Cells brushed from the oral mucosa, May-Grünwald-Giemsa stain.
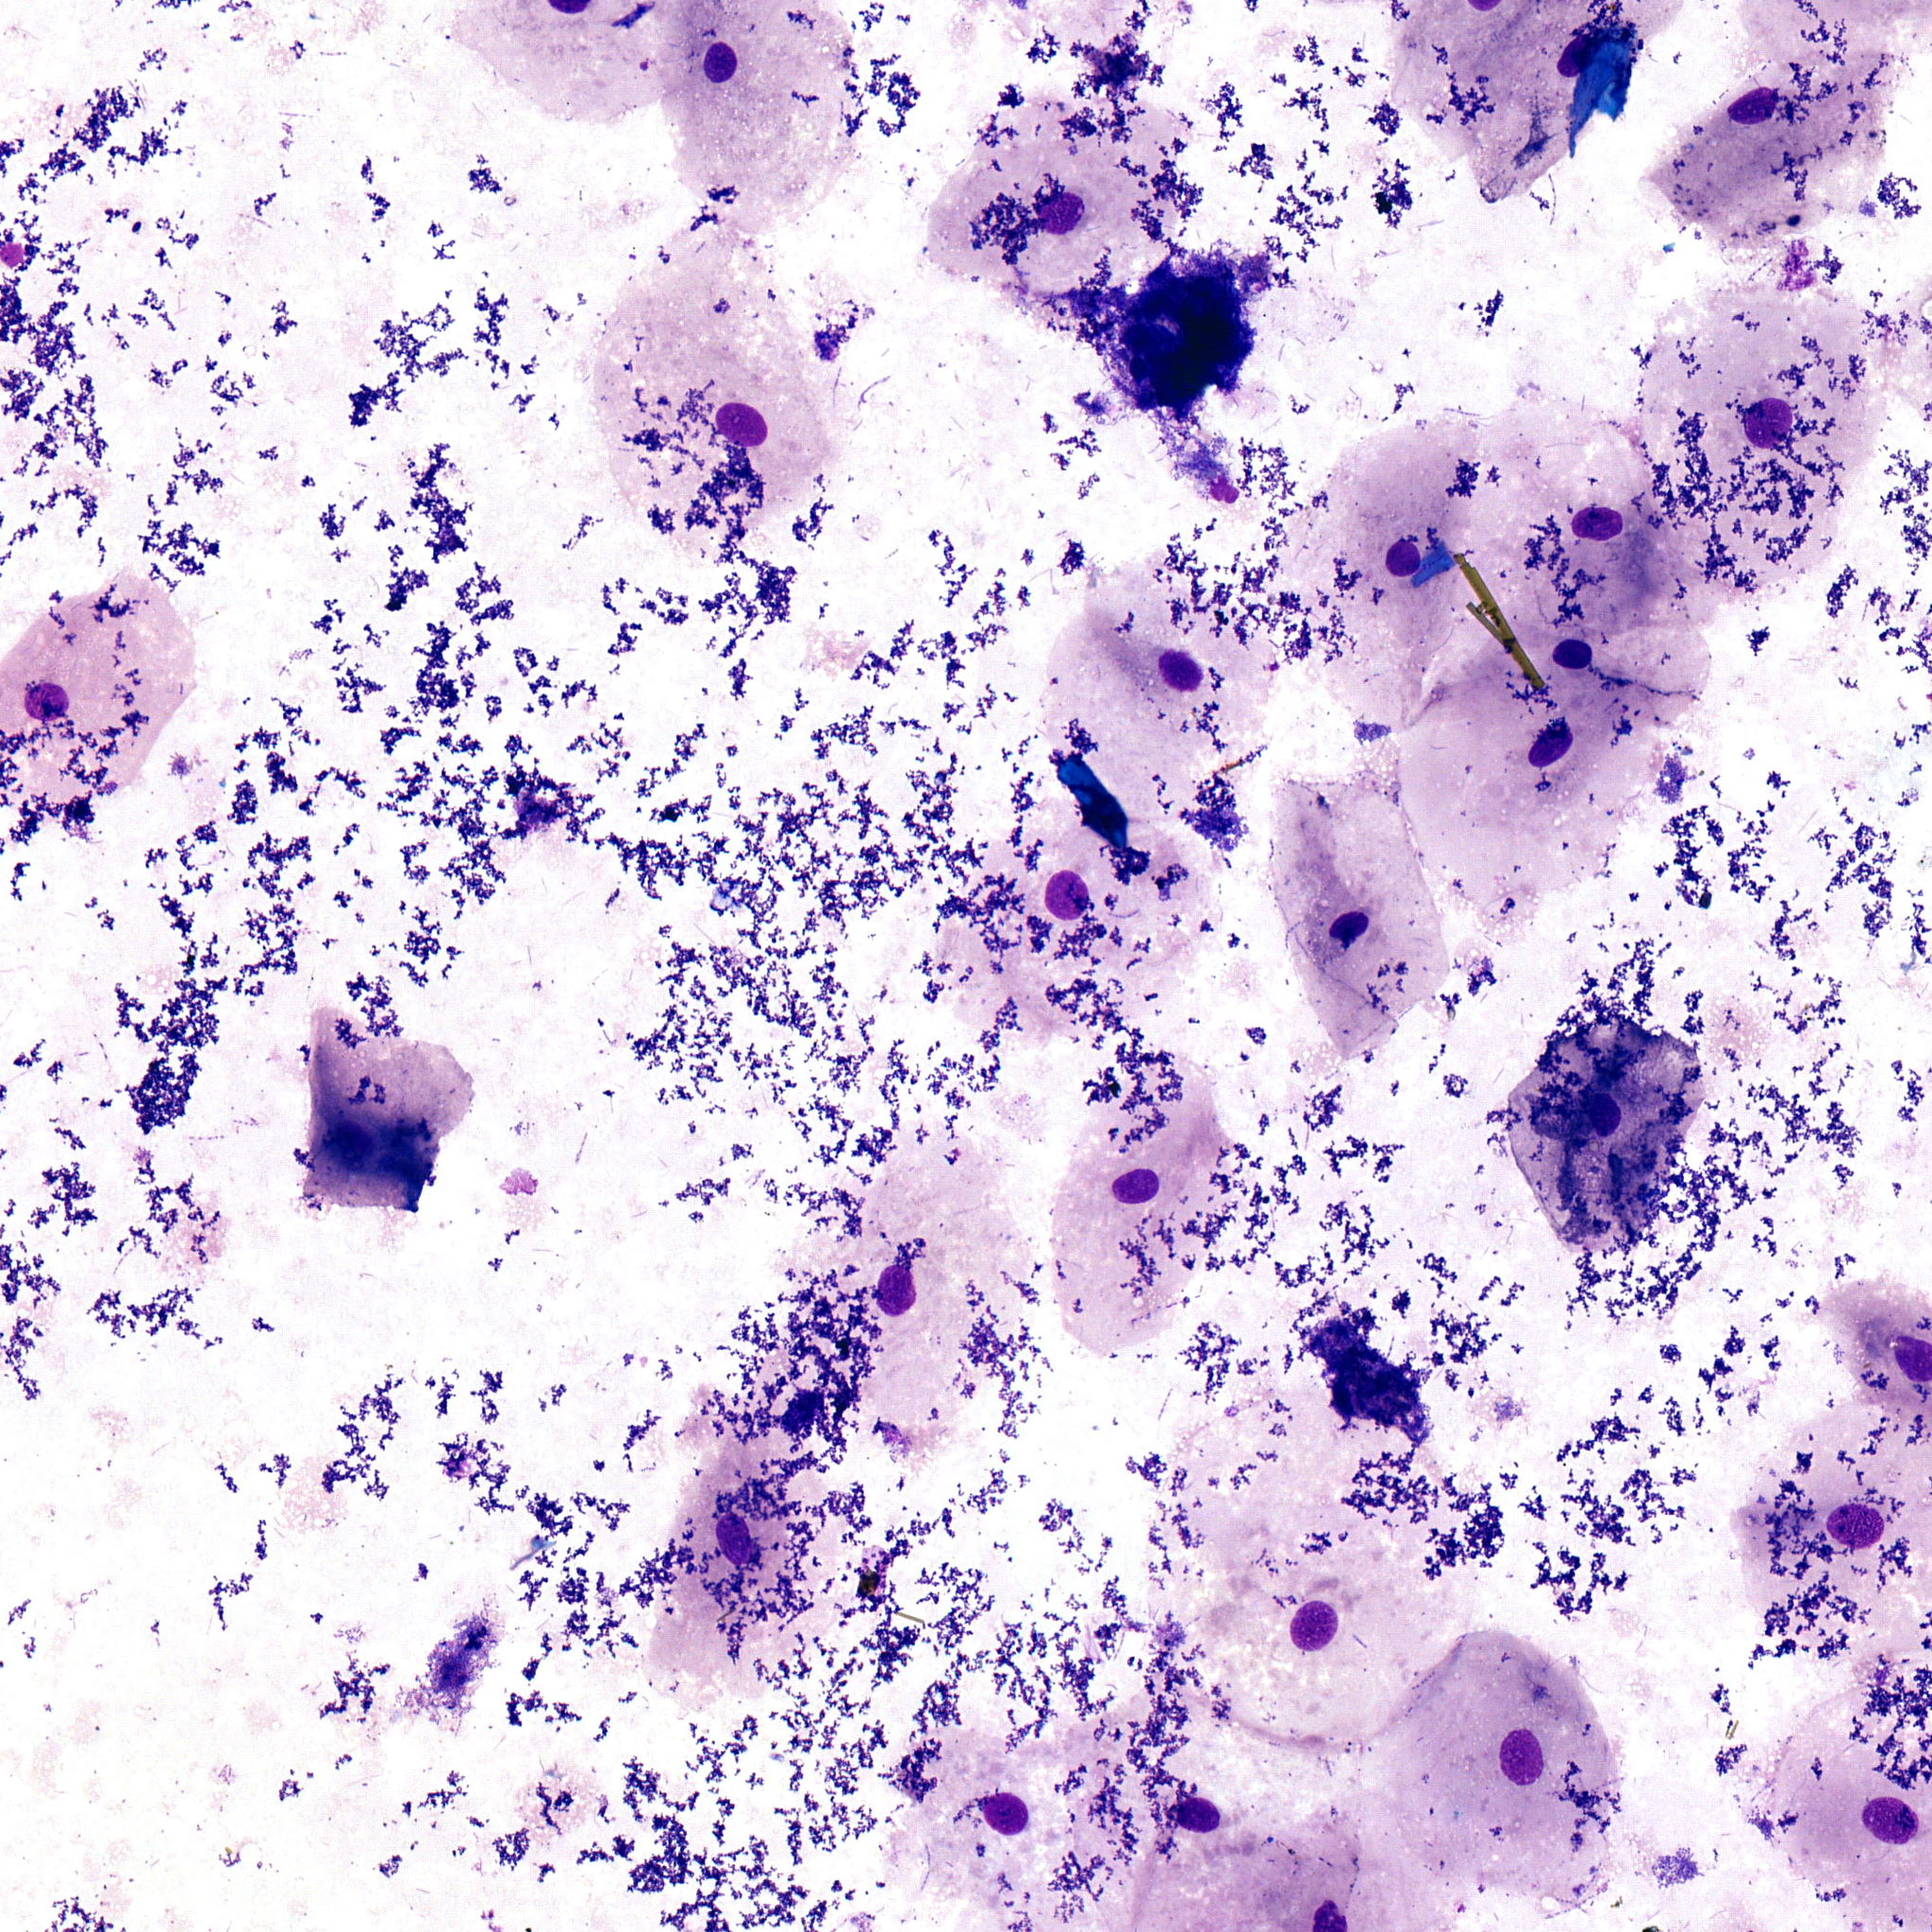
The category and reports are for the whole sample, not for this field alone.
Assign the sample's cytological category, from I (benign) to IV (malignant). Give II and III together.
Category I: normal or benign squamous epithelial cells, no cytological atypia.
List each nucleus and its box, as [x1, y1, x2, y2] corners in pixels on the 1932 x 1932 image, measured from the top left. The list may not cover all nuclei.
Nuclei: [547, 0, 591, 13]; [704, 42, 739, 83]; [1727, 88, 1777, 124]; [1039, 193, 1086, 236]; [1742, 397, 1793, 447]; [715, 403, 768, 446]; [1570, 508, 1624, 541]; [1386, 539, 1421, 577]; [1158, 649, 1204, 692]; [25, 682, 68, 722]; [1528, 722, 1573, 767]; [1043, 870, 1089, 920]; [1330, 912, 1368, 947]; [1591, 1094, 1621, 1135]; [1112, 1168, 1159, 1204]; [877, 1265, 916, 1318]; [1895, 1337, 1932, 1383]; [1826, 1505, 1884, 1548]; [715, 1514, 753, 1566]; [1290, 1602, 1339, 1652]; [1498, 1727, 1545, 1787]; [977, 1792, 1028, 1836]; [1175, 1798, 1219, 1834]; [1860, 1797, 1920, 1845]; [1313, 1900, 1347, 1932]
Original report on the patient: Normal.
Later read of this slide: NILM.